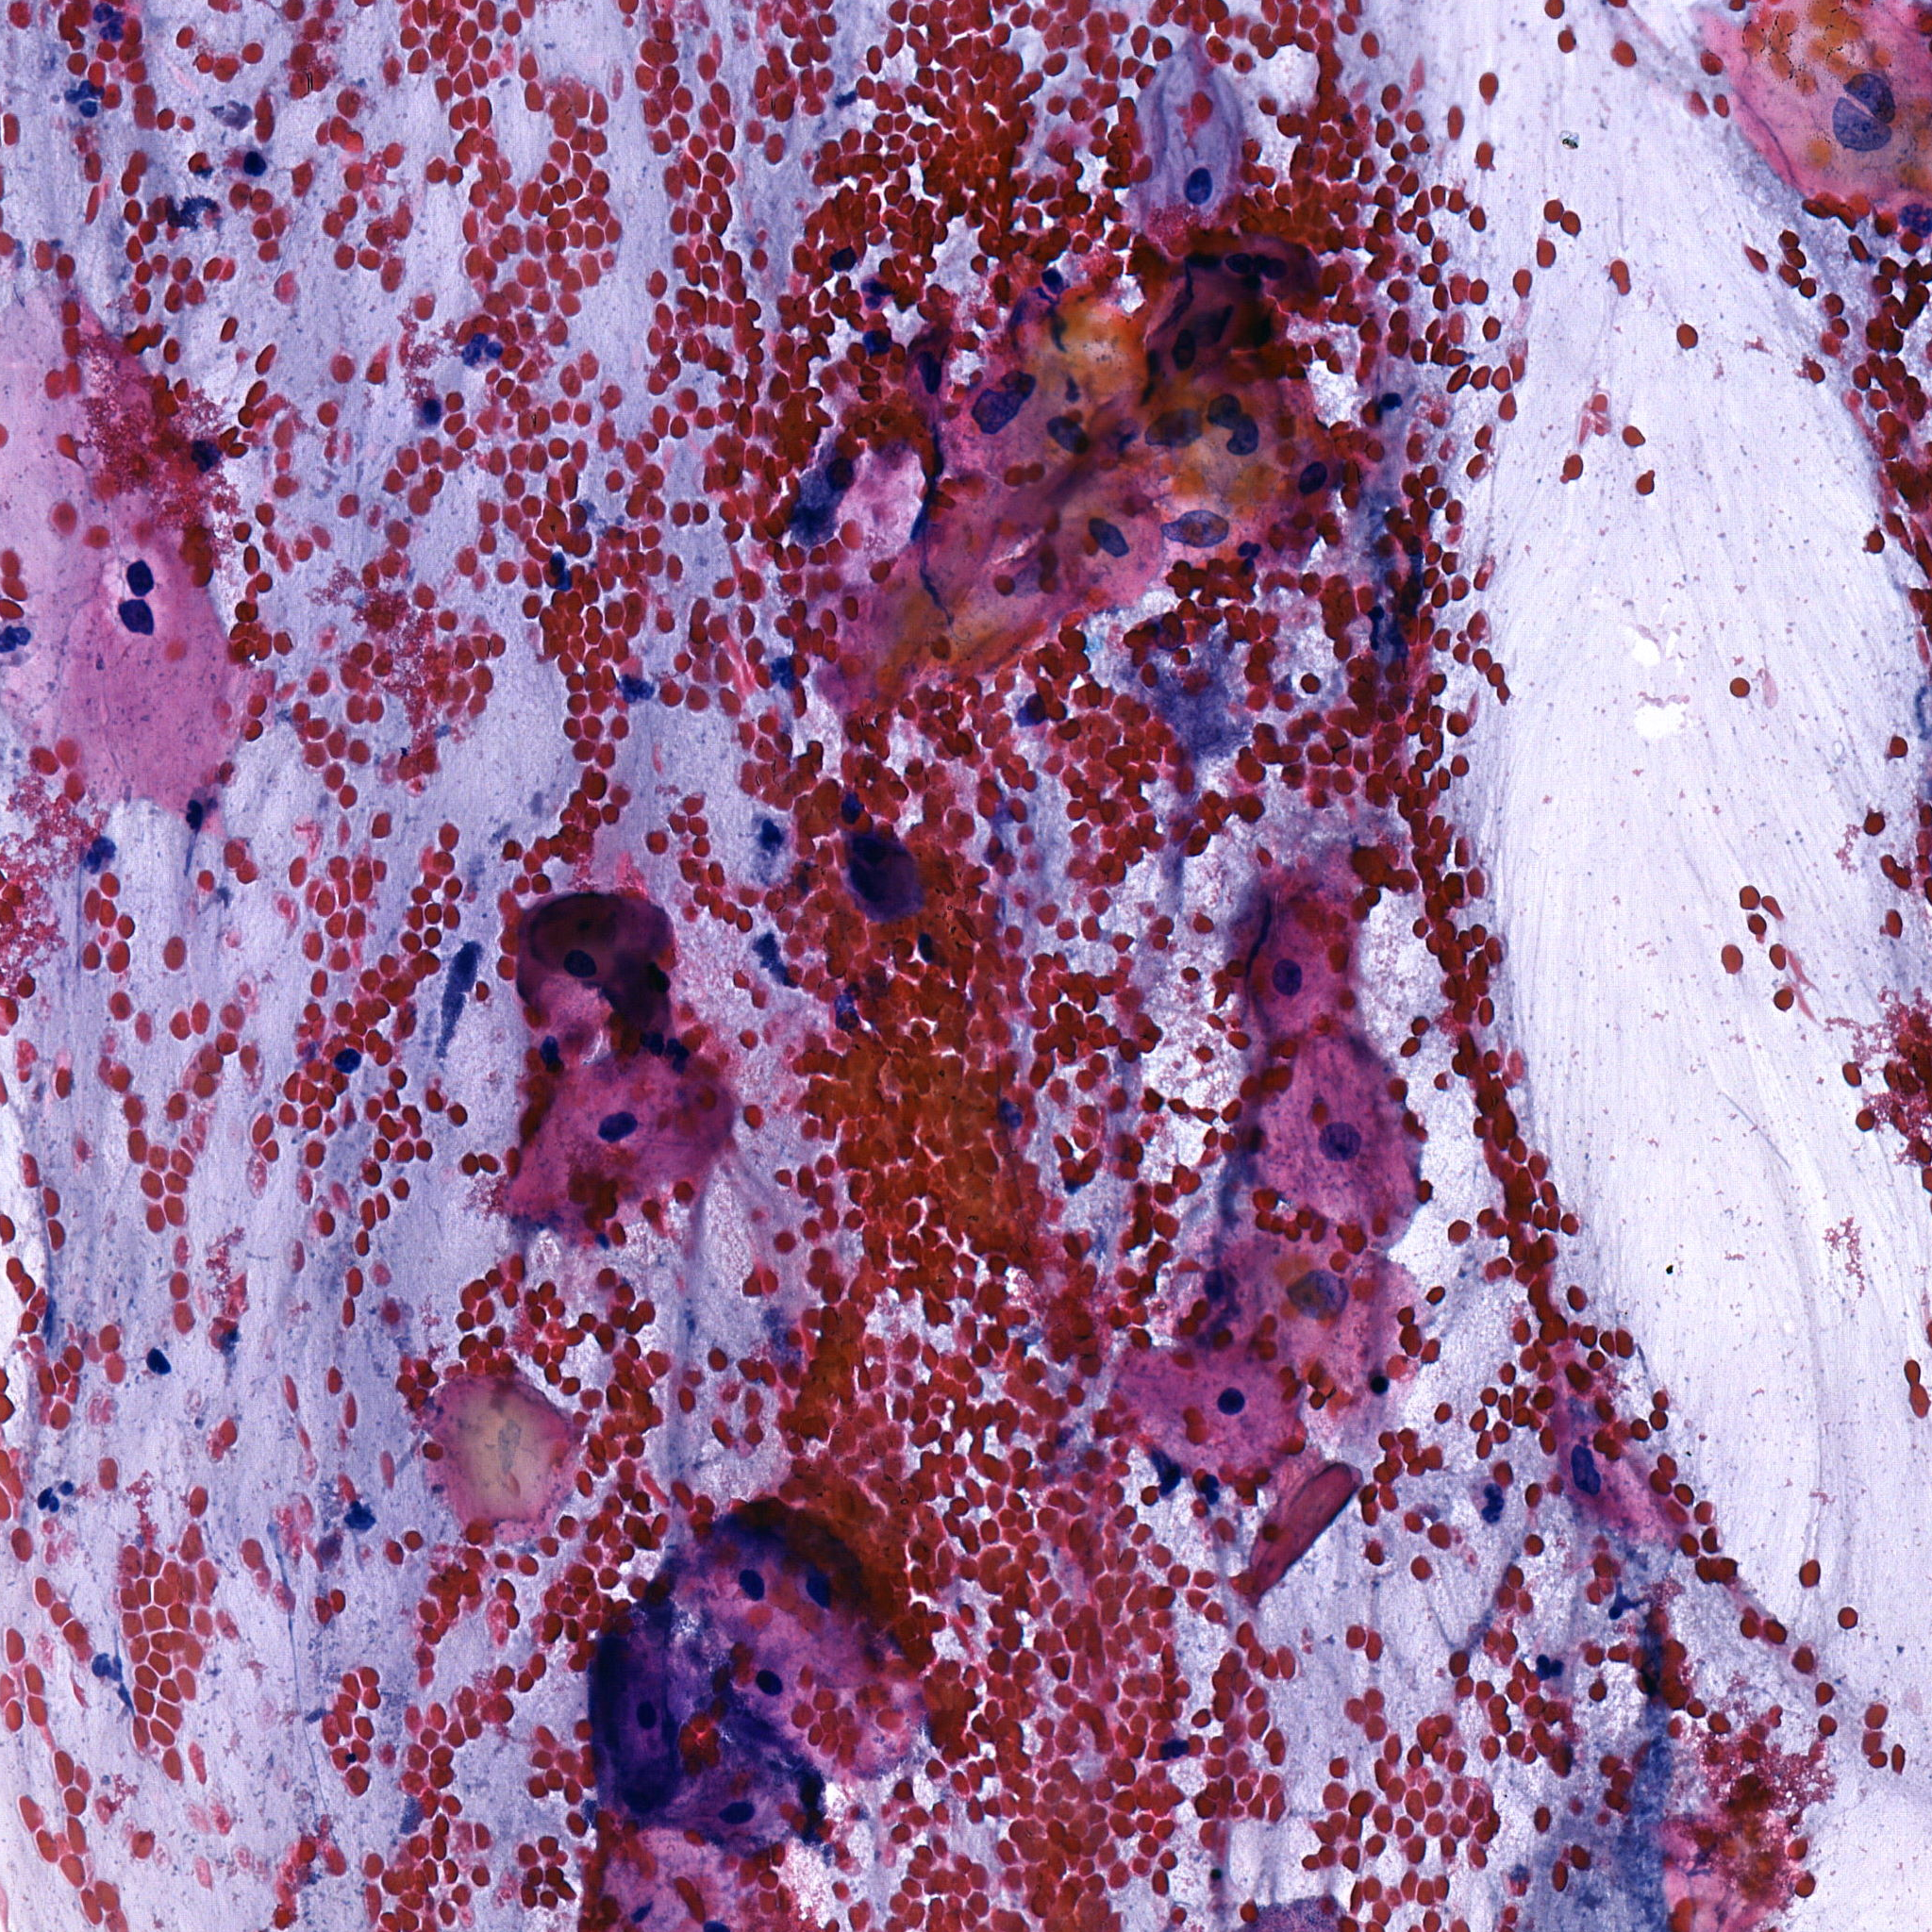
Cells brushed from the oral mucosa, Papanicolaou stain.
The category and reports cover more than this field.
Cytological category of the sample: II or III of IV, mild changes up to atypical or suspicious cells, not definitely malignant.
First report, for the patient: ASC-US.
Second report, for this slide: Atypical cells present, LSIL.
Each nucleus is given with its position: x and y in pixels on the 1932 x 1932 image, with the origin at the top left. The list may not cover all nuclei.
Nuclei: x=1871, y=96; x=1862, y=125; x=1198, y=187; x=1240, y=263; x=1184, y=350; x=1224, y=411; x=995, y=412; x=1173, y=427; x=1242, y=434; x=1067, y=435; x=1313, y=478; x=1195, y=528; x=1109, y=537; x=140, y=578; x=135, y=616; x=580, y=964; x=1287, y=977; x=617, y=1126; x=1340, y=1141; x=1317, y=1295; x=1231, y=1402; x=1586, y=1466; x=752, y=1585; x=818, y=1589; x=770, y=1683; x=647, y=1715; x=737, y=1813